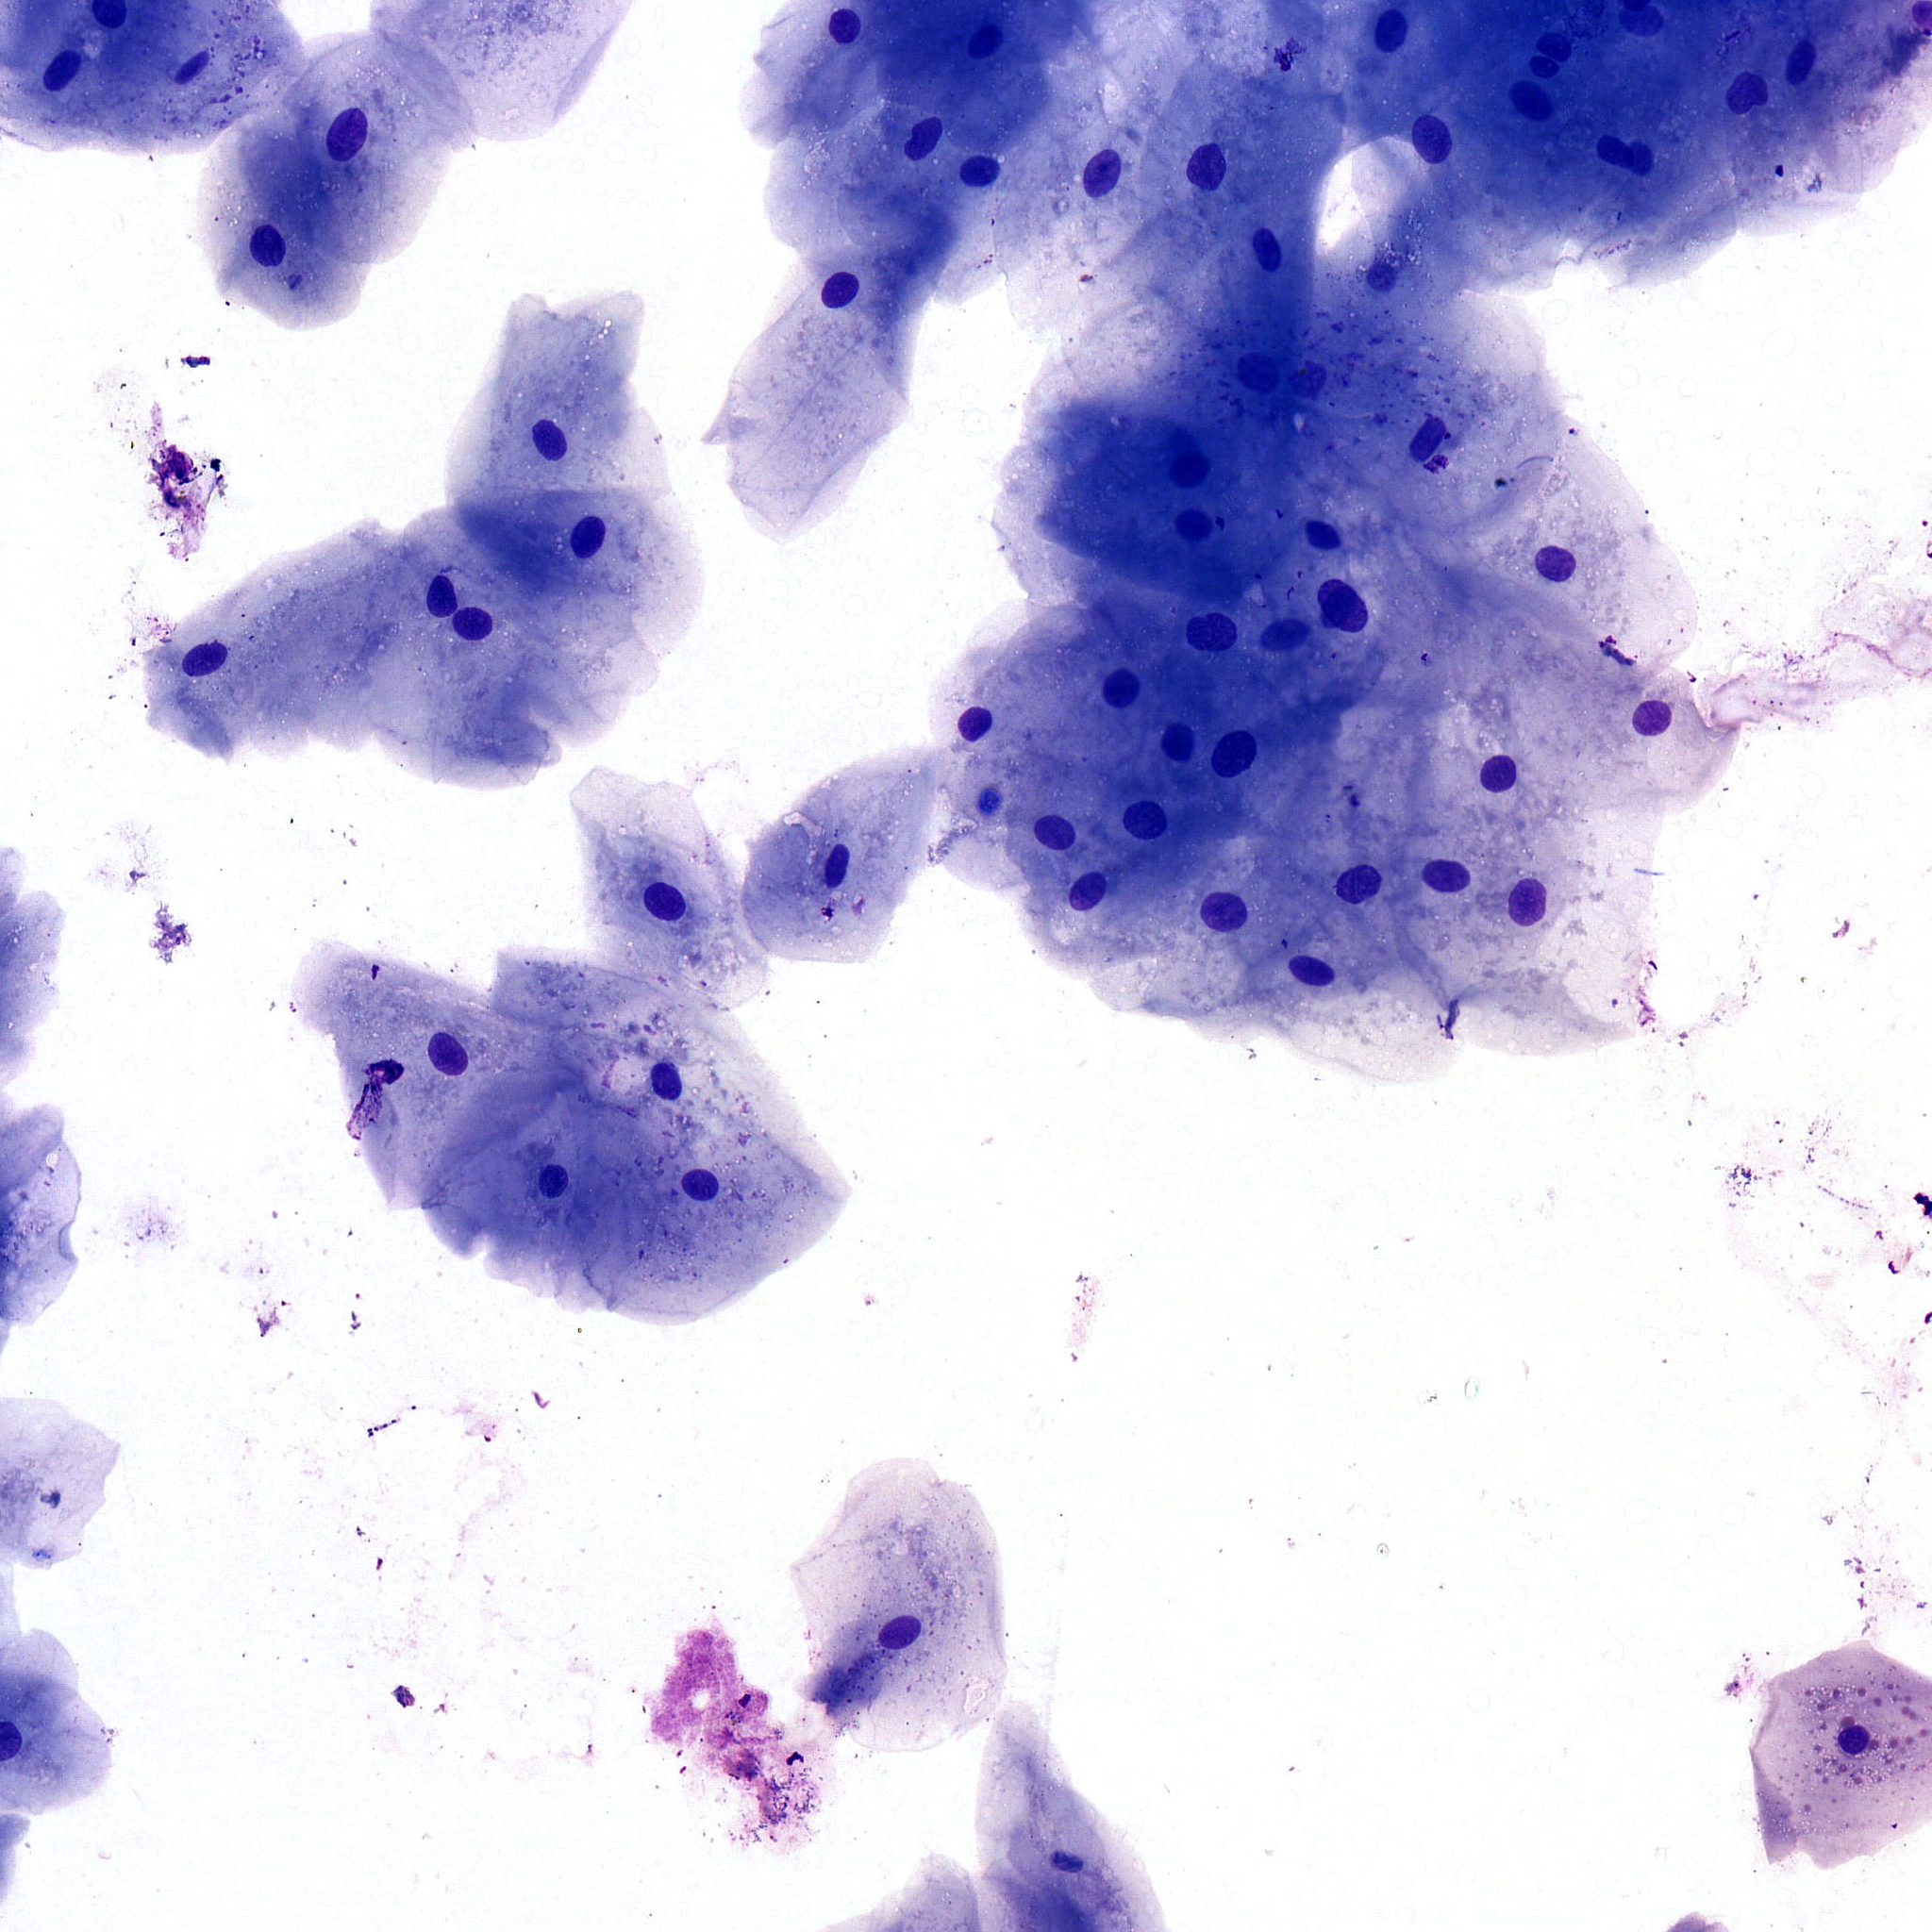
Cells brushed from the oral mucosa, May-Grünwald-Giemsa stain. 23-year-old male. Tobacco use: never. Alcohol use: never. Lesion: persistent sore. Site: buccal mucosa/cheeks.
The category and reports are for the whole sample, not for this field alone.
Sample category I (scale I to IV): normal or benign squamous epithelial cells, no cytological atypia.
Original report on the patient: Normal.
Later read of this slide: NILM.
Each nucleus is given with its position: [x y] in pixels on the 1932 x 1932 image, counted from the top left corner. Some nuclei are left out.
Nuclei: [109 14]; [1921 17]; [1642 20]; [844 26]; [1391 31]; [985 41]; [1800 61]; [62 70]; [1747 93]; [1532 100]; [347 134]; [923 138]; [1431 138]; [1623 153]; [1206 167]; [980 171]; [1102 173]; [267 245]; [1266 249]; [1381 275]; [840 290]; [1258 373]; [549 440]; [1428 440]; [1190 468]; [1197 525]; [1323 534]; [587 537]; [1555 564]; [441 595]; [1342 606]; [473 624]; [1211 632]; [1284 634]; [205 658]; [1120 688]; [1651 717]; [974 724]; [1177 741]; [1233 754]; [1498 774]; [1145 820]; [1054 833]; [836 865]; [1446 876]; [1358 884]; [1087 891]; [664 901]; [1527 901]; [1223 912]; [1311 971]; [448 1053]; [666 1081]; [553 1181]; [700 1184]; [899 1632]; [1854 1739]; [12 1740]; [1067 1862]